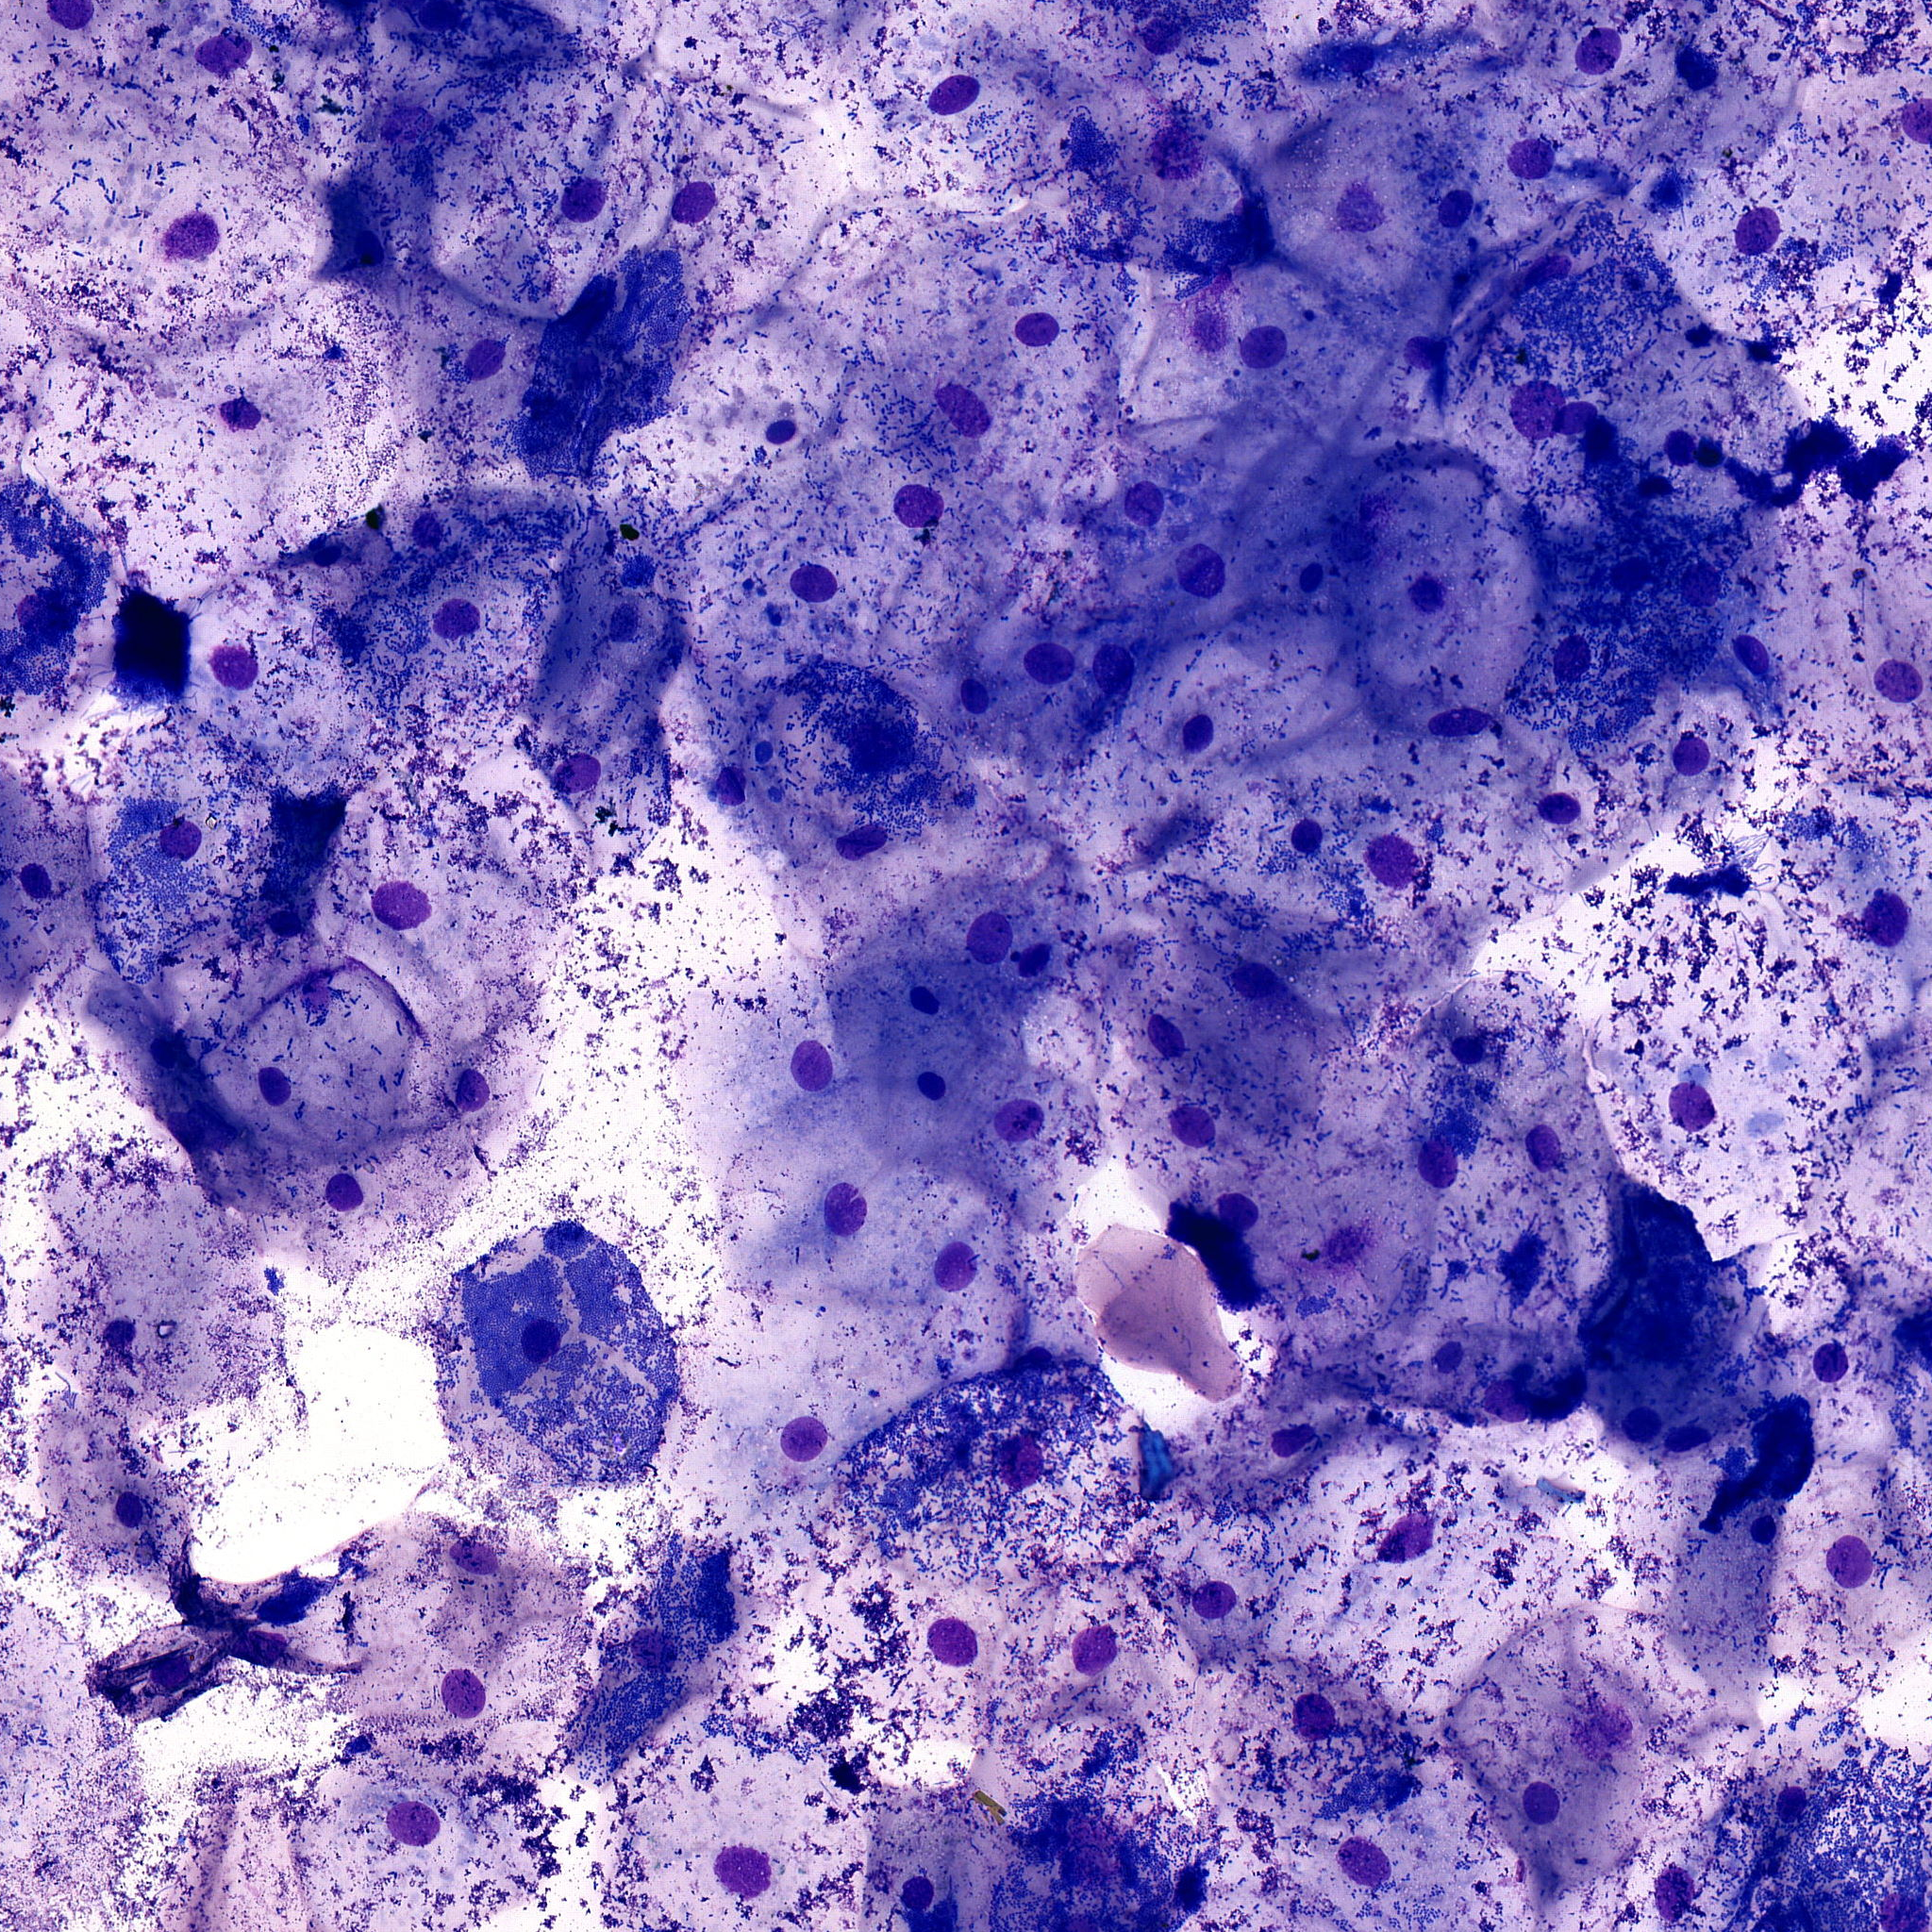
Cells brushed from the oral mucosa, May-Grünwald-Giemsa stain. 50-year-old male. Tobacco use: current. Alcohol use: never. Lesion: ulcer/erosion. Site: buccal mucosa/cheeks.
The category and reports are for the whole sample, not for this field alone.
The sample was graded category I on a scale from I to IV: benign squamous cells without atypia.
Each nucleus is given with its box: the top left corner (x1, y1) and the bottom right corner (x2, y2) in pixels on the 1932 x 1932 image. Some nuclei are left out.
Nuclei: x1=46, y1=0, x2=96, y2=30; x1=1143, y1=18, x2=1182, y2=55; x1=1574, y1=27, x2=1623, y2=75; x1=196, y1=36, x2=253, y2=77; x1=927, y1=75, x2=980, y2=115; x1=1902, y1=97, x2=1932, y2=144; x1=1148, y1=125, x2=1201, y2=182; x1=1507, y1=139, x2=1555, y2=181; x1=560, y1=175, x2=608, y2=224; x1=672, y1=180, x2=717, y2=225; x1=1337, y1=182, x2=1385, y2=231; x1=1436, y1=191, x2=1474, y2=228; x1=1736, y1=206, x2=1779, y2=256; x1=162, y1=212, x2=219, y2=264; x1=1015, y1=312, x2=1059, y2=346; x1=1193, y1=309, x2=1230, y2=355; x1=1240, y1=326, x2=1287, y2=370; x1=462, y1=341, x2=504, y2=378; x1=1512, y1=380, x2=1564, y2=440; x1=933, y1=384, x2=990, y2=438; x1=219, y1=396, x2=260, y2=432; x1=767, y1=421, x2=793, y2=442; x1=1124, y1=480, x2=1165, y2=527; x1=892, y1=484, x2=944, y2=529; x1=411, y1=511, x2=443, y2=548; x1=1175, y1=544, x2=1224, y2=598; x1=791, y1=563, x2=838, y2=604; x1=1407, y1=576, x2=1446, y2=616; x1=432, y1=598, x2=480, y2=640; x1=611, y1=606, x2=638, y2=641; x1=1555, y1=637, x2=1591, y2=682; x1=1023, y1=643, x2=1074, y2=685; x1=210, y1=644, x2=258, y2=691; x1=1092, y1=643, x2=1135, y2=695; x1=1872, y1=660, x2=1924, y2=702; x1=960, y1=680, x2=989, y2=711; x1=1427, y1=708, x2=1490, y2=737; x1=1184, y1=718, x2=1213, y2=750; x1=1674, y1=733, x2=1710, y2=776; x1=555, y1=753, x2=601, y2=794; x1=1538, y1=791, x2=1580, y2=824; x1=1293, y1=822, x2=1321, y2=851; x1=161, y1=821, x2=201, y2=858; x1=1367, y1=835, x2=1422, y2=889; x1=19, y1=863, x2=51, y2=899; x1=372, y1=880, x2=431, y2=930; x1=968, y1=913, x2=1011, y2=965; x1=1232, y1=961, x2=1277, y2=998; x1=1145, y1=1015, x2=1184, y2=1057; x1=791, y1=1040, x2=832, y2=1091; x1=259, y1=1067, x2=290, y2=1107; x1=457, y1=1071, x2=489, y2=1110; x1=1670, y1=1084, x2=1714, y2=1130; x1=991, y1=1100, x2=1042, y2=1141; x1=1168, y1=1107, x2=1214, y2=1149; x1=1525, y1=1124, x2=1560, y2=1172; x1=1416, y1=1142, x2=1458, y2=1190; x1=325, y1=1174, x2=365, y2=1212; x1=823, y1=1183, x2=867, y2=1236; x1=1216, y1=1192, x2=1258, y2=1231; x1=1326, y1=1224, x2=1370, y2=1265; x1=935, y1=1241, x2=976, y2=1292; x1=103, y1=1321, x2=134, y2=1347; x1=521, y1=1321, x2=559, y2=1363; x1=1812, y1=1343, x2=1849, y2=1383; x1=779, y1=1416, x2=827, y2=1463; x1=999, y1=1435, x2=1042, y2=1491; x1=115, y1=1491, x2=143, y2=1528; x1=1826, y1=1535, x2=1873, y2=1588; x1=1192, y1=1579, x2=1238, y2=1619; x1=927, y1=1618, x2=977, y2=1667; x1=632, y1=1629, x2=673, y2=1672; x1=1071, y1=1624, x2=1118, y2=1677; x1=441, y1=1669, x2=486, y2=1720; x1=1293, y1=1692, x2=1336, y2=1742; x1=1524, y1=1782, x2=1559, y2=1825; x1=386, y1=1802, x2=441, y2=1848; x1=1337, y1=1836, x2=1391, y2=1885; x1=716, y1=1845, x2=771, y2=1899; x1=1656, y1=1864, x2=1696, y2=1921; x1=902, y1=1877, x2=932, y2=1909
First report, for the patient: Normal.
Second report, for this slide: NILM.